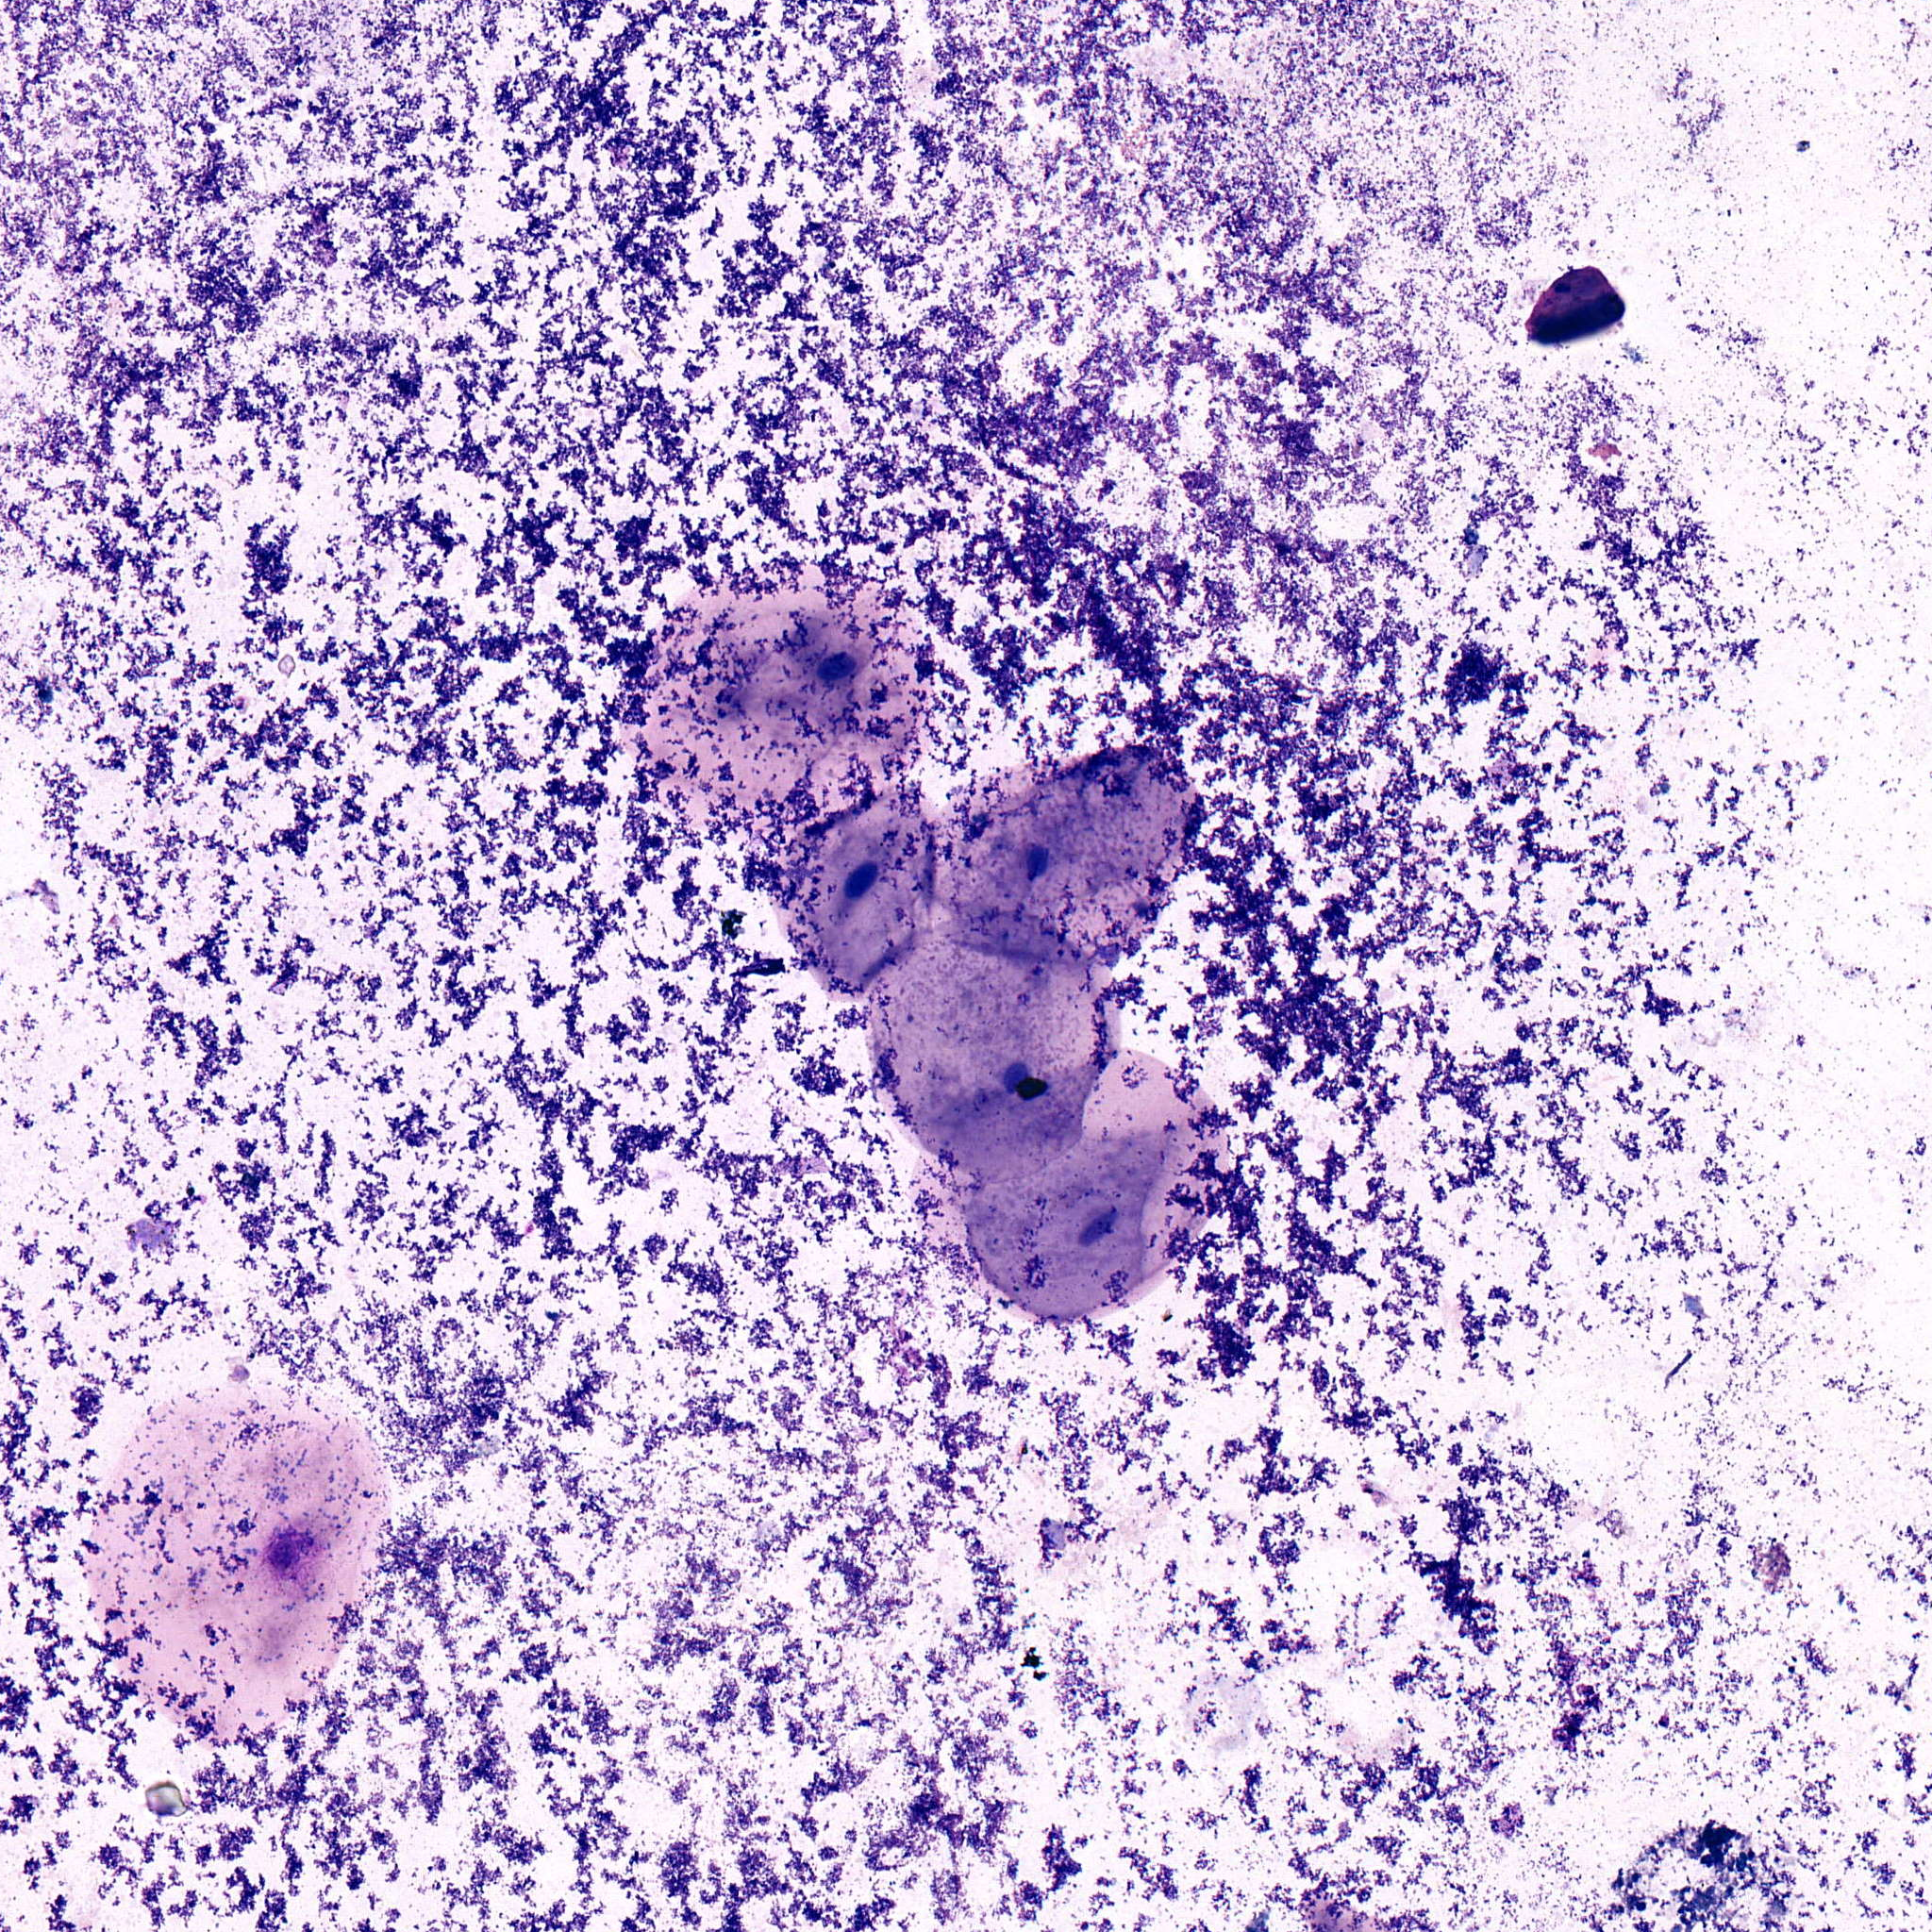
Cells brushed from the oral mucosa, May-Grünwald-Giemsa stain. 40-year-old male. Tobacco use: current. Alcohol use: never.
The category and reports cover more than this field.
Cytological category of the sample: I of IV, benign squamous cells without atypia.
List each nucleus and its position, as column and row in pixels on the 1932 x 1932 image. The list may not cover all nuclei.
Nuclei: column 837, row 666; column 1037, row 864; column 862, row 880; column 1015, row 1077; column 1099, row 1227; column 283, row 1555
First report, for the patient: Normal.
Second report, for this slide: NILM.